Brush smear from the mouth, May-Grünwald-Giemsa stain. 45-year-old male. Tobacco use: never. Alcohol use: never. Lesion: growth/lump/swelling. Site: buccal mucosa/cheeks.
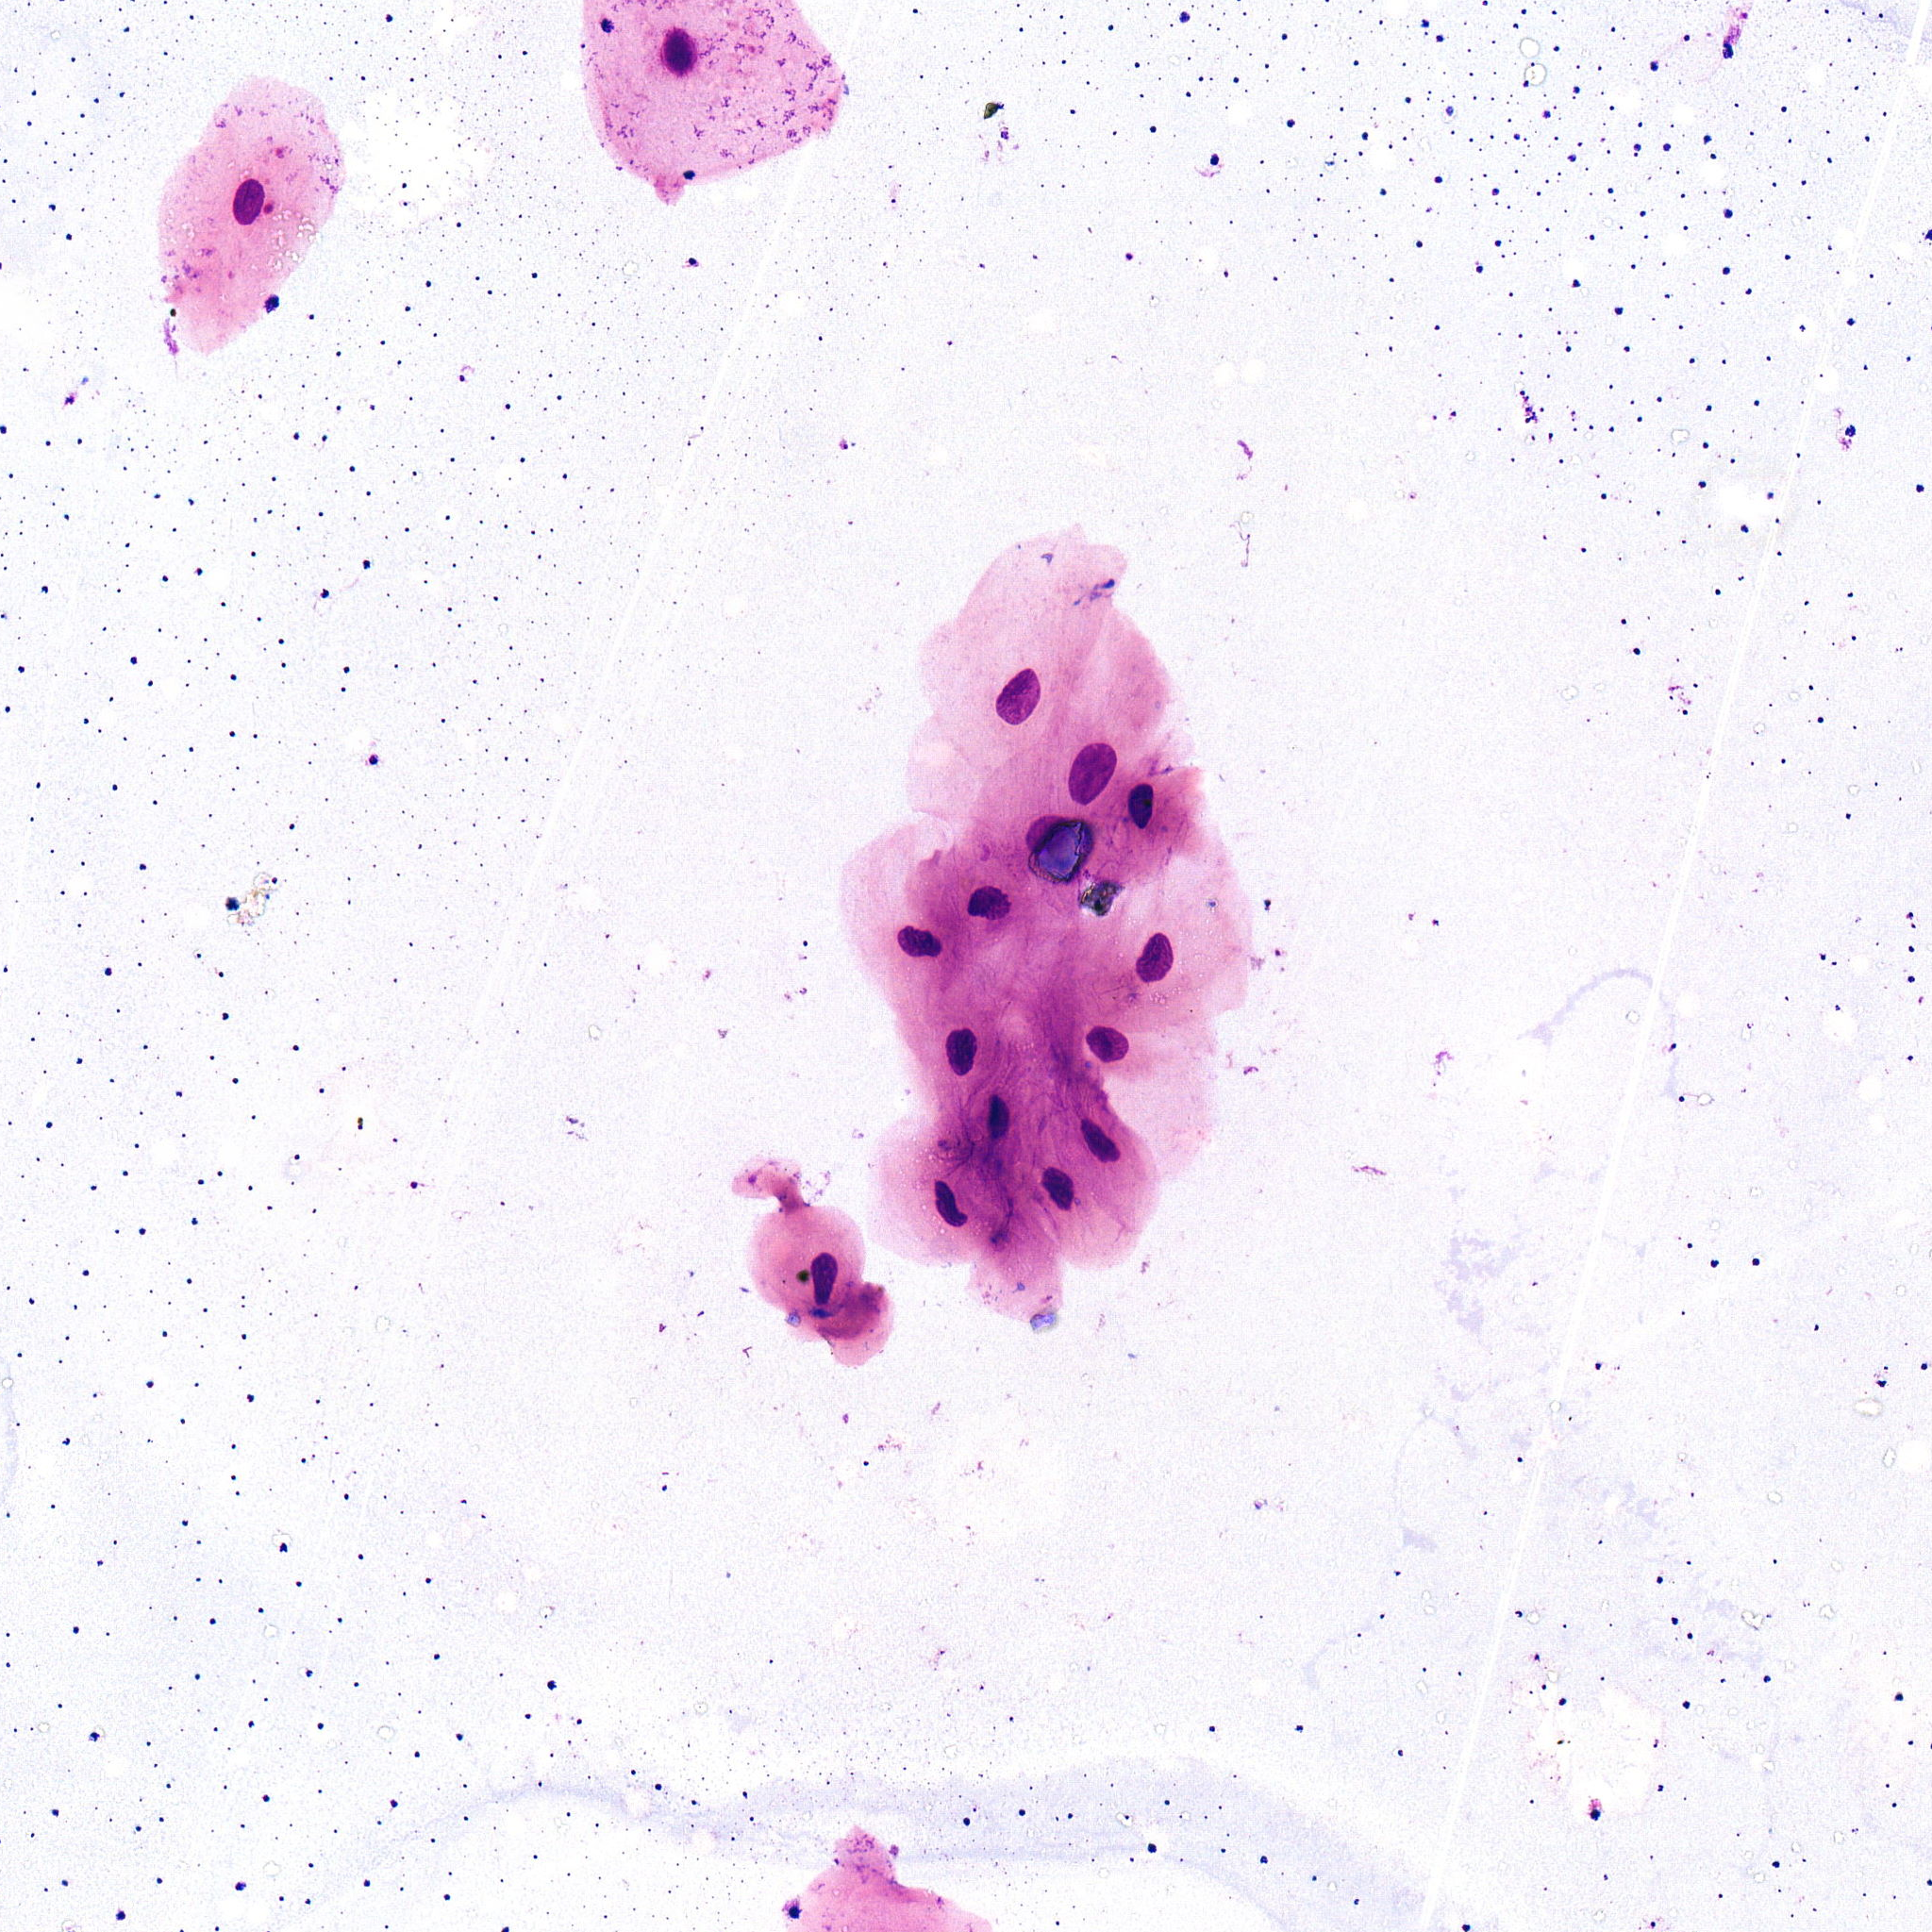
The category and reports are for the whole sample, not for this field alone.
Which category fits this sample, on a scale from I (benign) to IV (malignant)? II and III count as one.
Category I: normal or benign squamous epithelial cells, no cytological atypia.
Patient's initial cytology report: Normal.
Review of this slide: Normal.
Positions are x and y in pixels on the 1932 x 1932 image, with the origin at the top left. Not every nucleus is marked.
Nuclei: x=679, y=53; x=249, y=202; x=1018, y=696; x=1092, y=774; x=1141, y=806; x=989, y=902; x=913, y=942; x=1155, y=958; x=1107, y=1043; x=960, y=1053; x=1000, y=1117; x=1058, y=1178; x=825, y=1271